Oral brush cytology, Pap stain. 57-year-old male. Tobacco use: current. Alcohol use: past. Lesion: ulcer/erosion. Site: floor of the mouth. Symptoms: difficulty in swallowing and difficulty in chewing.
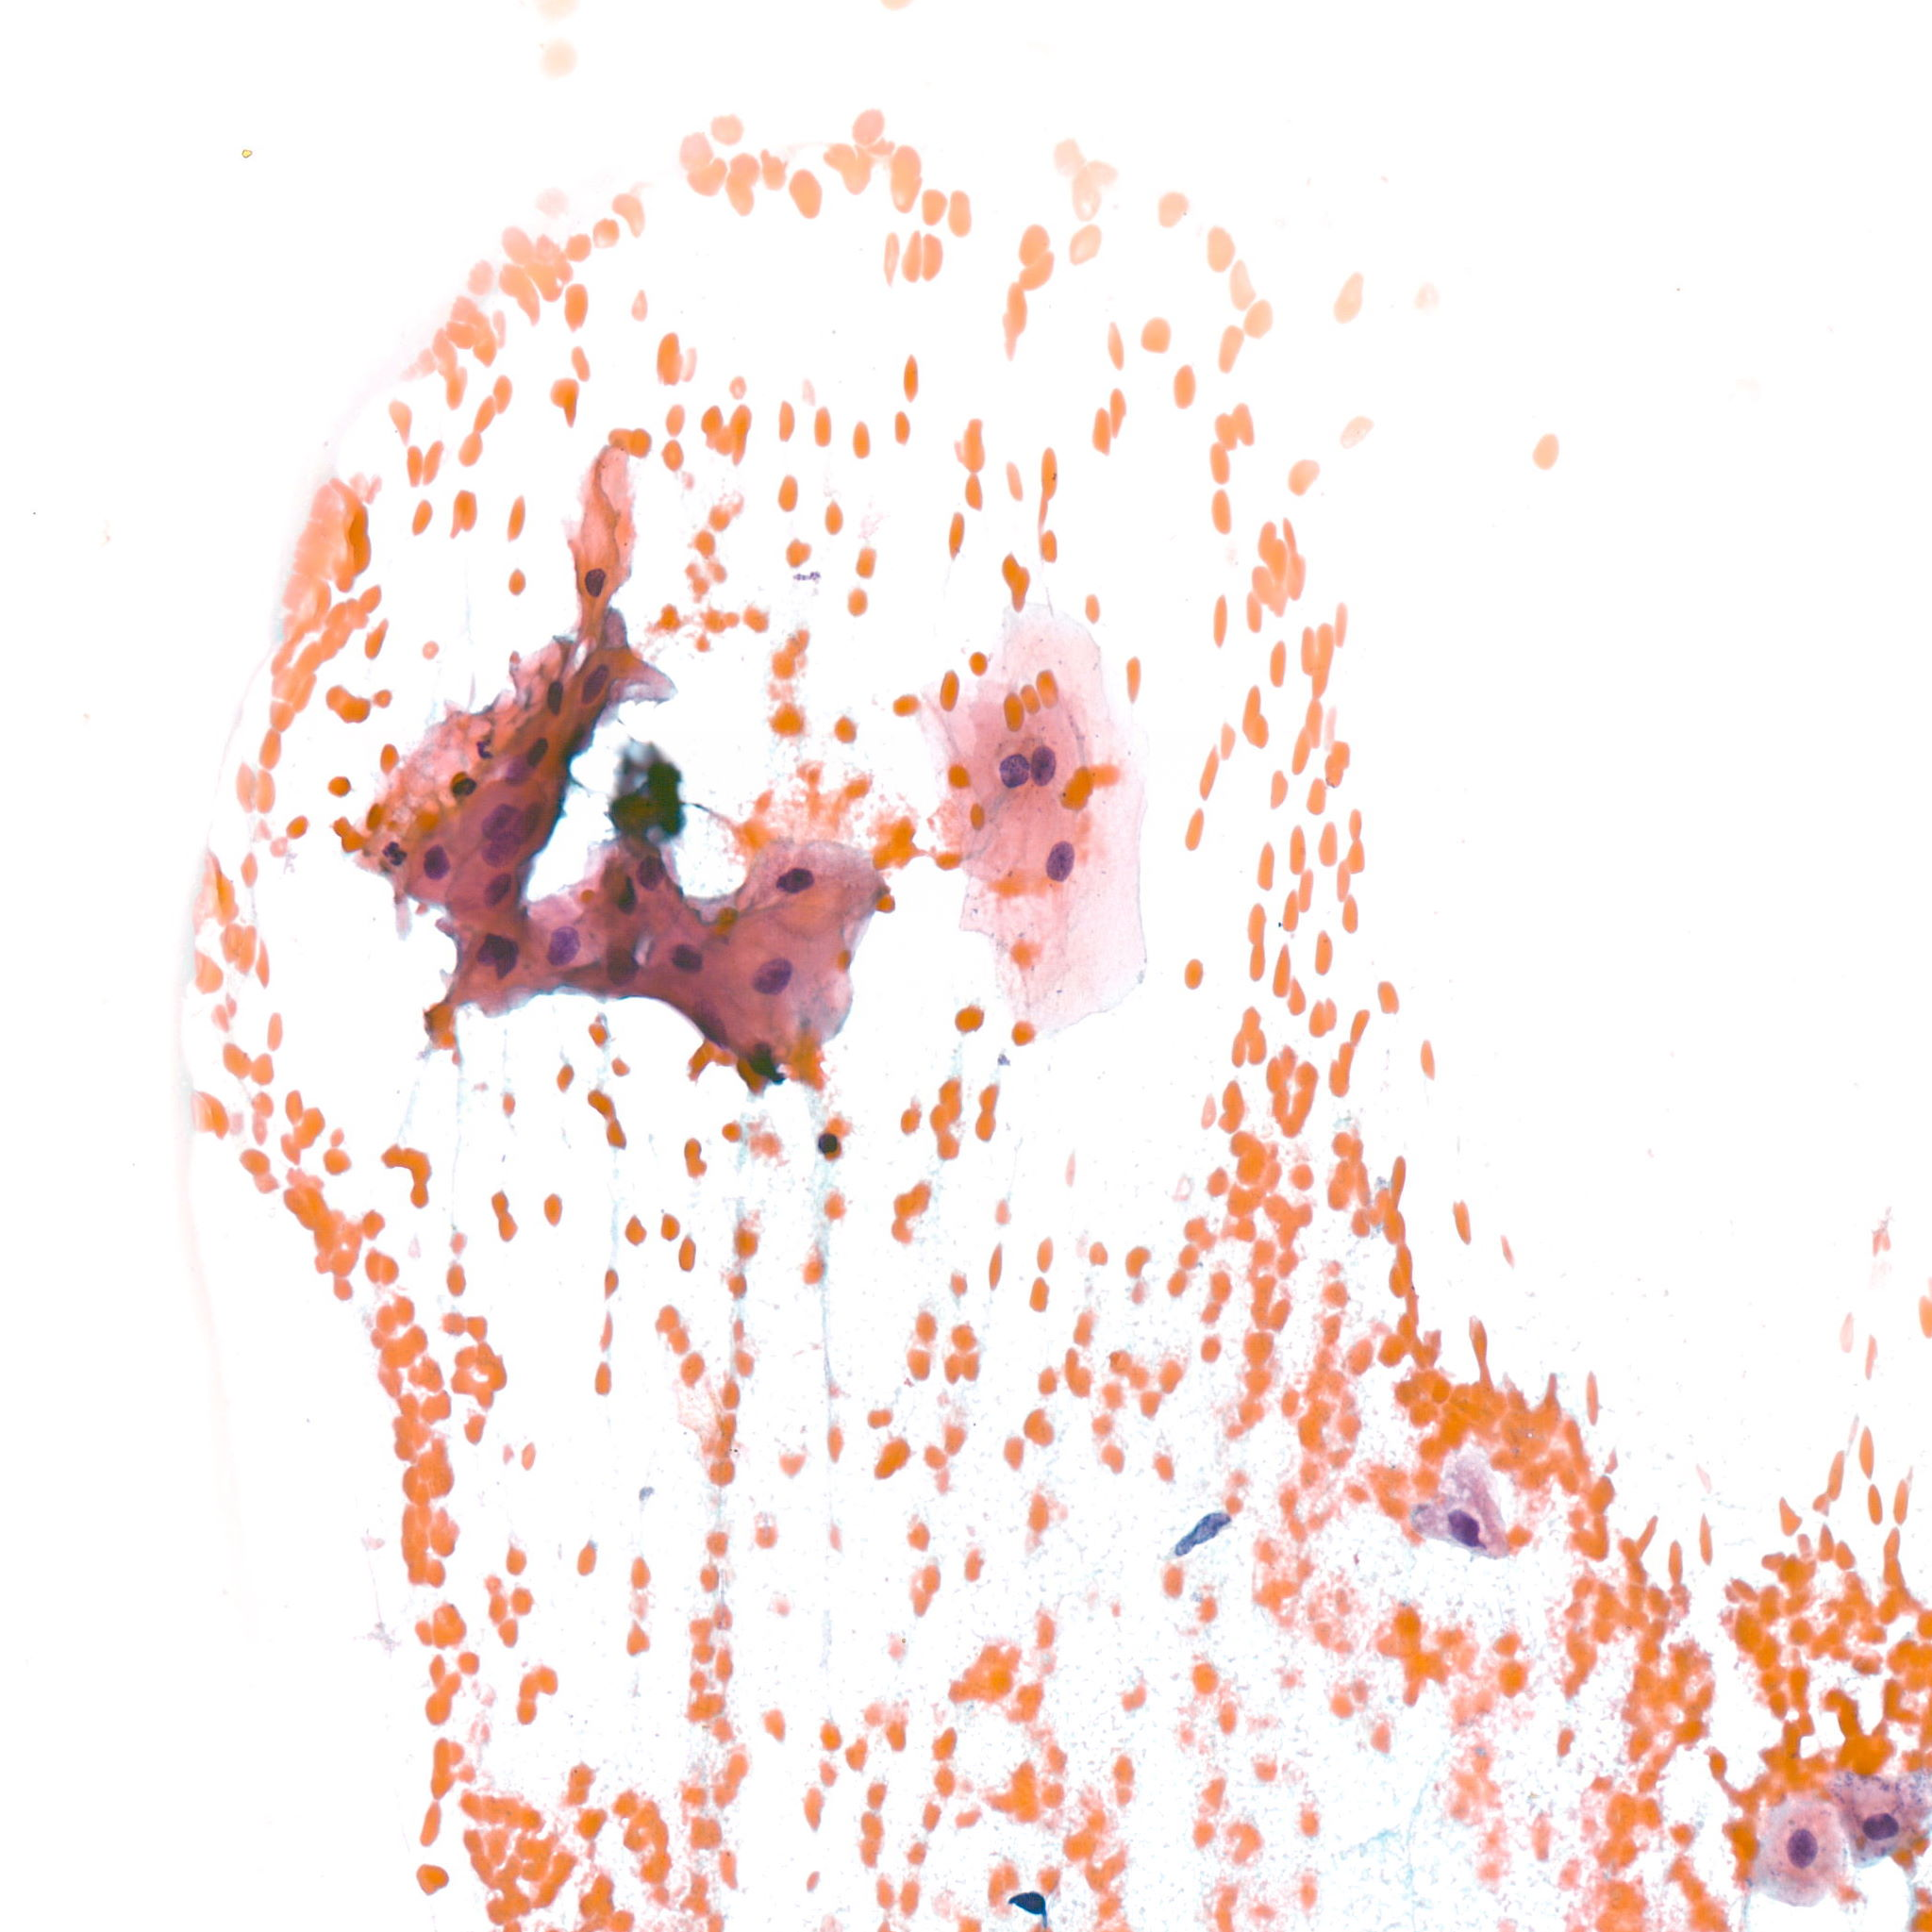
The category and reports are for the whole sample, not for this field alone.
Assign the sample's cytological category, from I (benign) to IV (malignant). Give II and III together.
Category II or III: changes from mild to suspicious, short of a definite malignant diagnosis.
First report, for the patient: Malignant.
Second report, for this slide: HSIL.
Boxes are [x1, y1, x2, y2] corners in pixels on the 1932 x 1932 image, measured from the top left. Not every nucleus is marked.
Nuclei: [583, 568, 607, 597]; [583, 665, 609, 701]; [546, 681, 562, 714]; [526, 738, 548, 768]; [1030, 746, 1055, 785]; [506, 757, 530, 784]; [999, 753, 1029, 788]; [452, 776, 476, 797]; [485, 806, 514, 839]; [514, 803, 541, 842]; [484, 833, 518, 867]; [1045, 841, 1074, 882]; [424, 846, 449, 879]; [639, 858, 665, 889]; [776, 867, 813, 893]; [485, 874, 513, 907]; [620, 877, 636, 913]; [547, 927, 580, 966]; [478, 934, 518, 977]; [672, 944, 702, 971]; [607, 948, 639, 985]; [753, 960, 791, 994]; [696, 1004, 726, 1043]; [1449, 1509, 1479, 1546]; [1862, 1813, 1899, 1840]; [1786, 1828, 1817, 1869]